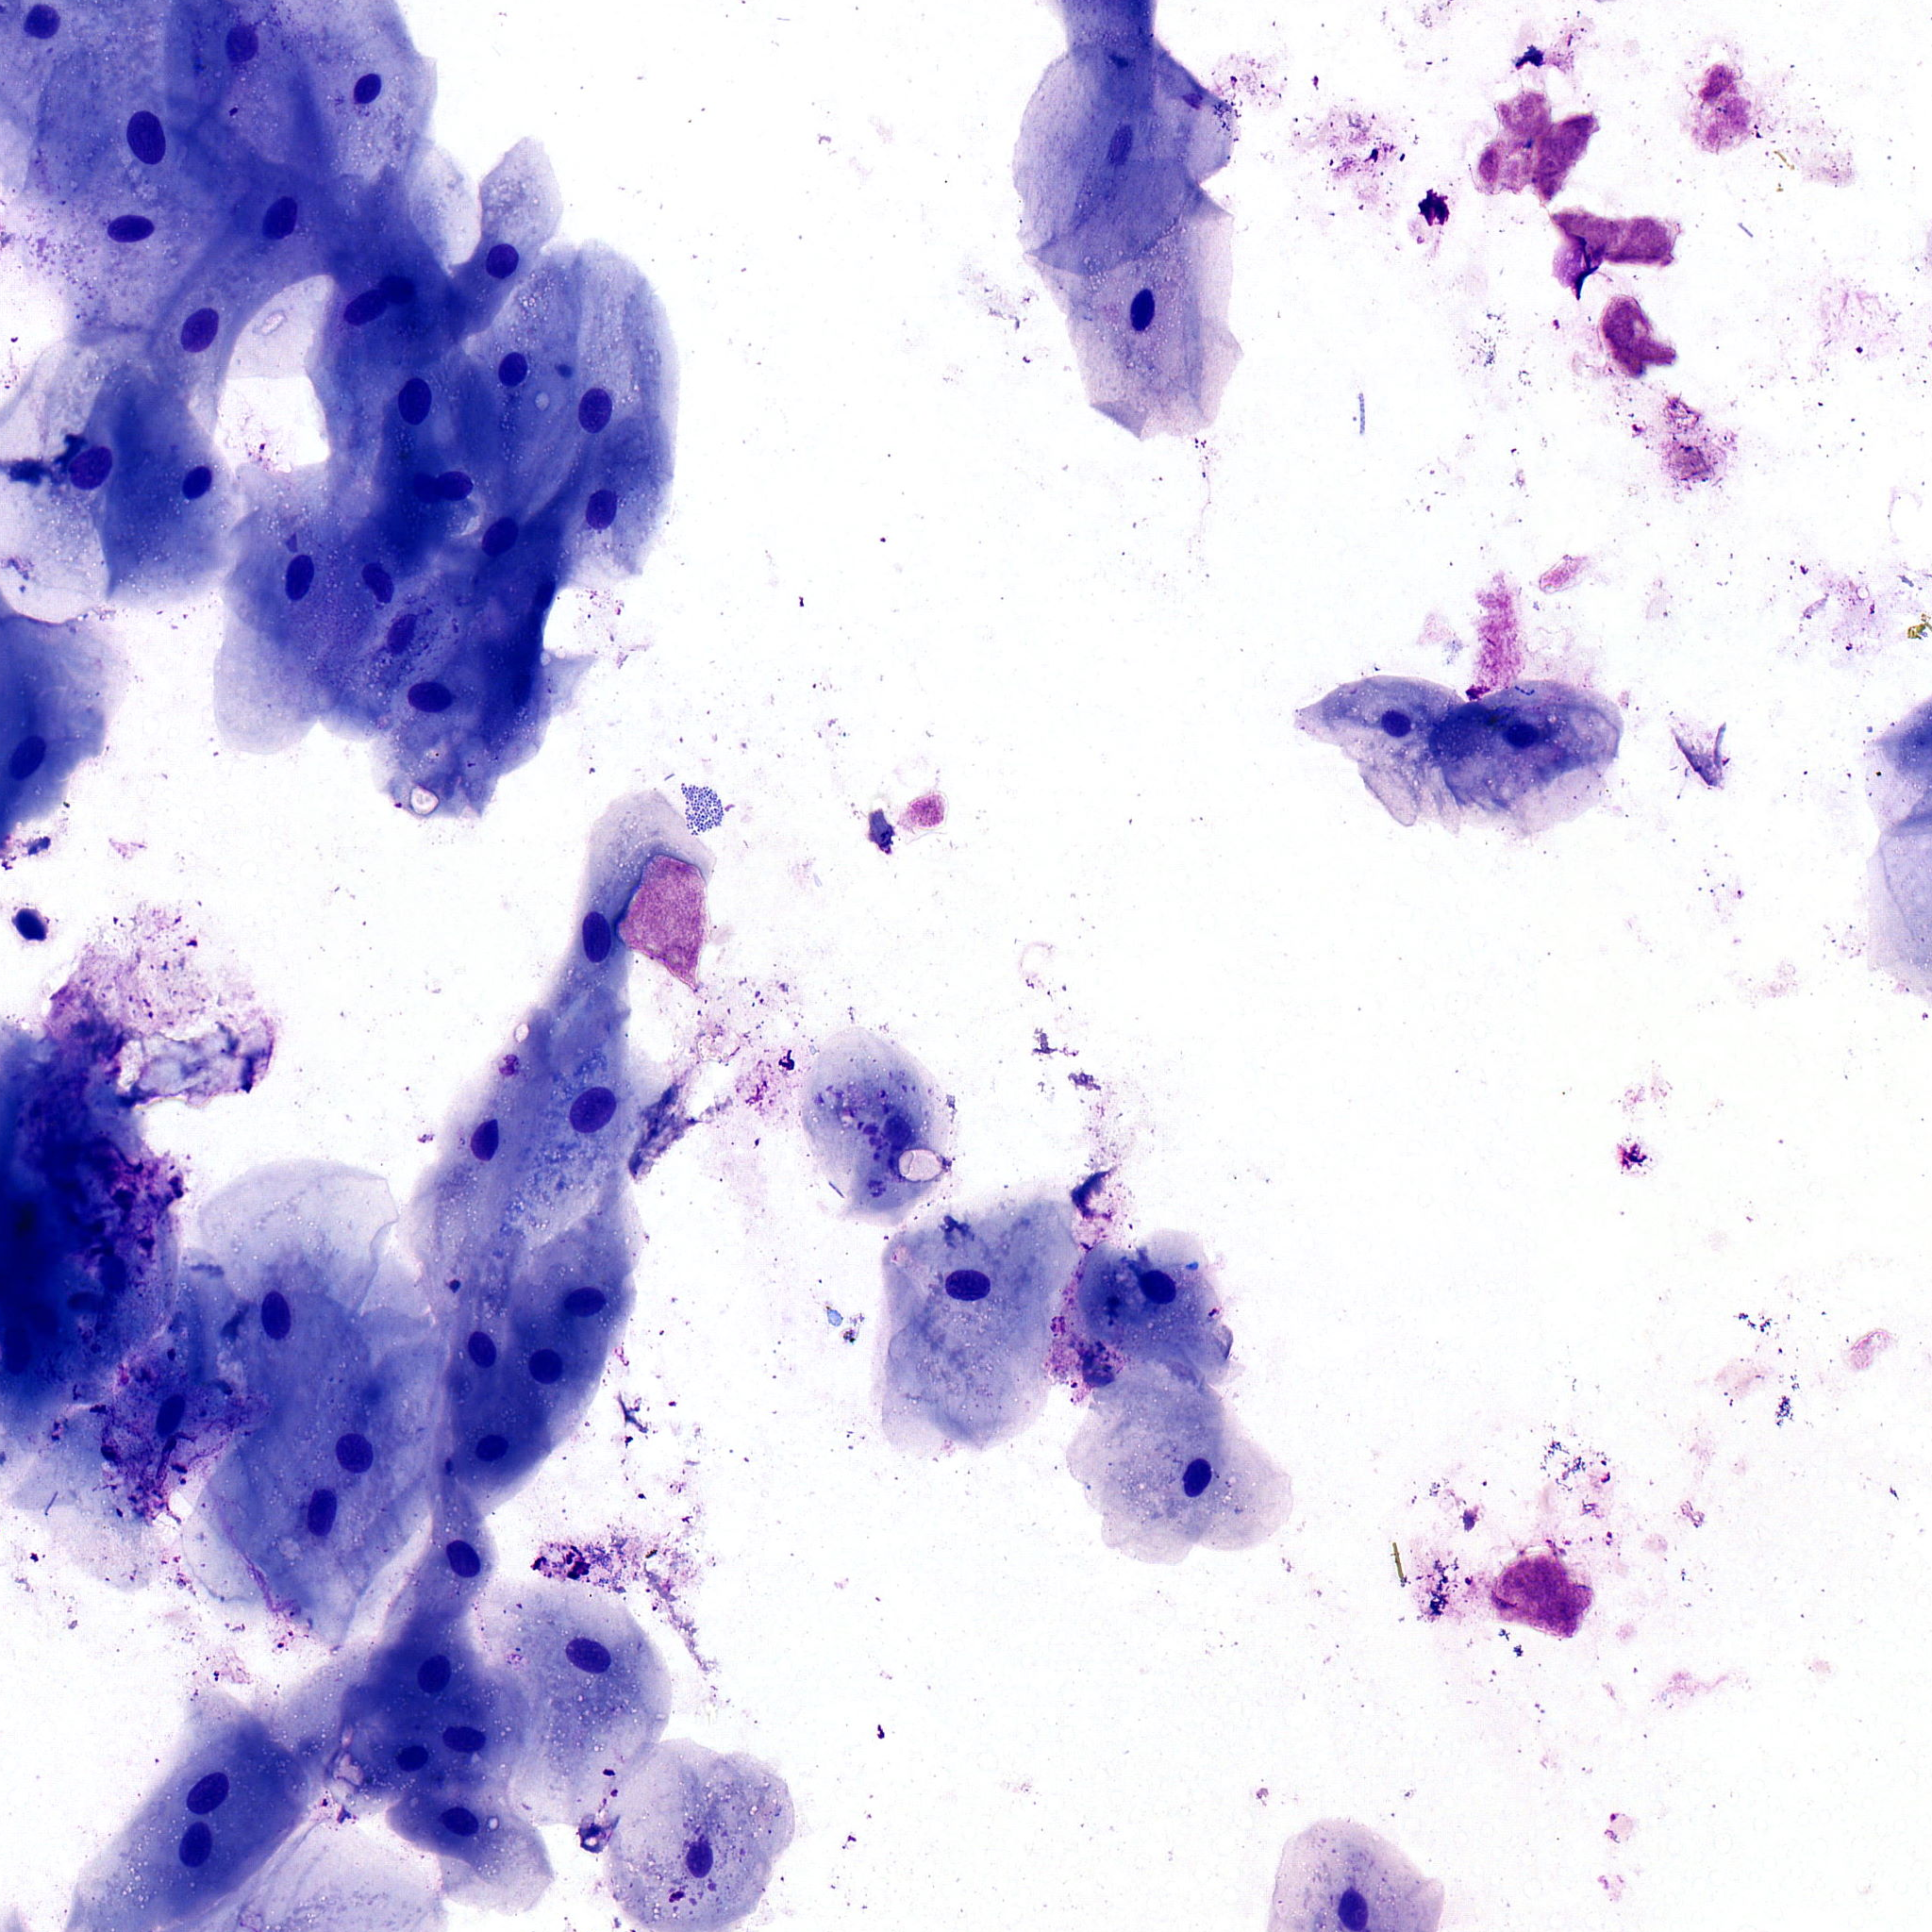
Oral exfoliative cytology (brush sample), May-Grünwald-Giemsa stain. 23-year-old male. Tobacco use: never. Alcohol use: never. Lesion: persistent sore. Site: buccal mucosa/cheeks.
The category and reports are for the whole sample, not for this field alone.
Cytological category of the sample: I of IV, normal or benign squamous epithelial cells, no cytological atypia.
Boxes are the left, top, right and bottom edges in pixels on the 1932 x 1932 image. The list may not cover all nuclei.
Nuclei: left=23, top=4, right=60, bottom=39; left=225, top=25, right=258, bottom=65; left=353, top=74, right=381, bottom=103; left=125, top=110, right=166, bottom=163; left=1108, top=125, right=1133, bottom=165; left=262, top=197, right=298, bottom=239; left=107, top=214, right=154, bottom=243; left=484, top=242, right=521, bottom=280; left=380, top=277, right=417, bottom=305; left=342, top=289, right=387, bottom=326; left=1128, top=288, right=1156, bottom=331; left=179, top=308, right=219, bottom=353; left=497, top=352, right=528, bottom=387; left=397, top=376, right=431, bottom=425; left=577, top=387, right=612, bottom=432; left=65, top=445, right=113, bottom=490; left=184, top=467, right=211, bottom=499; left=436, top=472, right=473, bottom=500; left=585, top=490, right=618, bottom=530; left=480, top=517, right=520, bottom=558; left=284, top=554, right=315, bottom=600; left=363, top=564, right=393, bottom=603; left=389, top=616, right=413, bottom=652; left=407, top=680, right=454, bottom=713; left=1379, top=709, right=1413, bottom=738; left=1503, top=720, right=1541, bottom=749; left=9, top=736, right=45, bottom=780; left=580, top=911, right=613, bottom=962; left=568, top=1087, right=617, bottom=1133; left=885, top=1116, right=910, bottom=1144; left=943, top=1268, right=991, bottom=1301; left=1138, top=1268, right=1176, bottom=1305; left=563, top=1287, right=608, bottom=1317; left=260, top=1291, right=291, bottom=1340; left=465, top=1330, right=497, bottom=1368; left=527, top=1348, right=563, bottom=1384; left=156, top=1395, right=182, bottom=1437; left=475, top=1434, right=508, bottom=1462; left=335, top=1432, right=374, bottom=1473; left=1183, top=1458, right=1211, bottom=1496; left=306, top=1489, right=338, bottom=1537; left=444, top=1540, right=482, bottom=1578; left=565, top=1637, right=611, bottom=1674; left=416, top=1654, right=453, bottom=1695; left=442, top=1725, right=486, bottom=1755; left=399, top=1746, right=427, bottom=1771; left=186, top=1772, right=228, bottom=1814; left=440, top=1806, right=480, bottom=1837; left=178, top=1822, right=213, bottom=1867; left=687, top=1844, right=712, bottom=1877; left=1339, top=1888, right=1369, bottom=1929
Patient's initial cytology report: Normal.
Review of this slide: NILM.